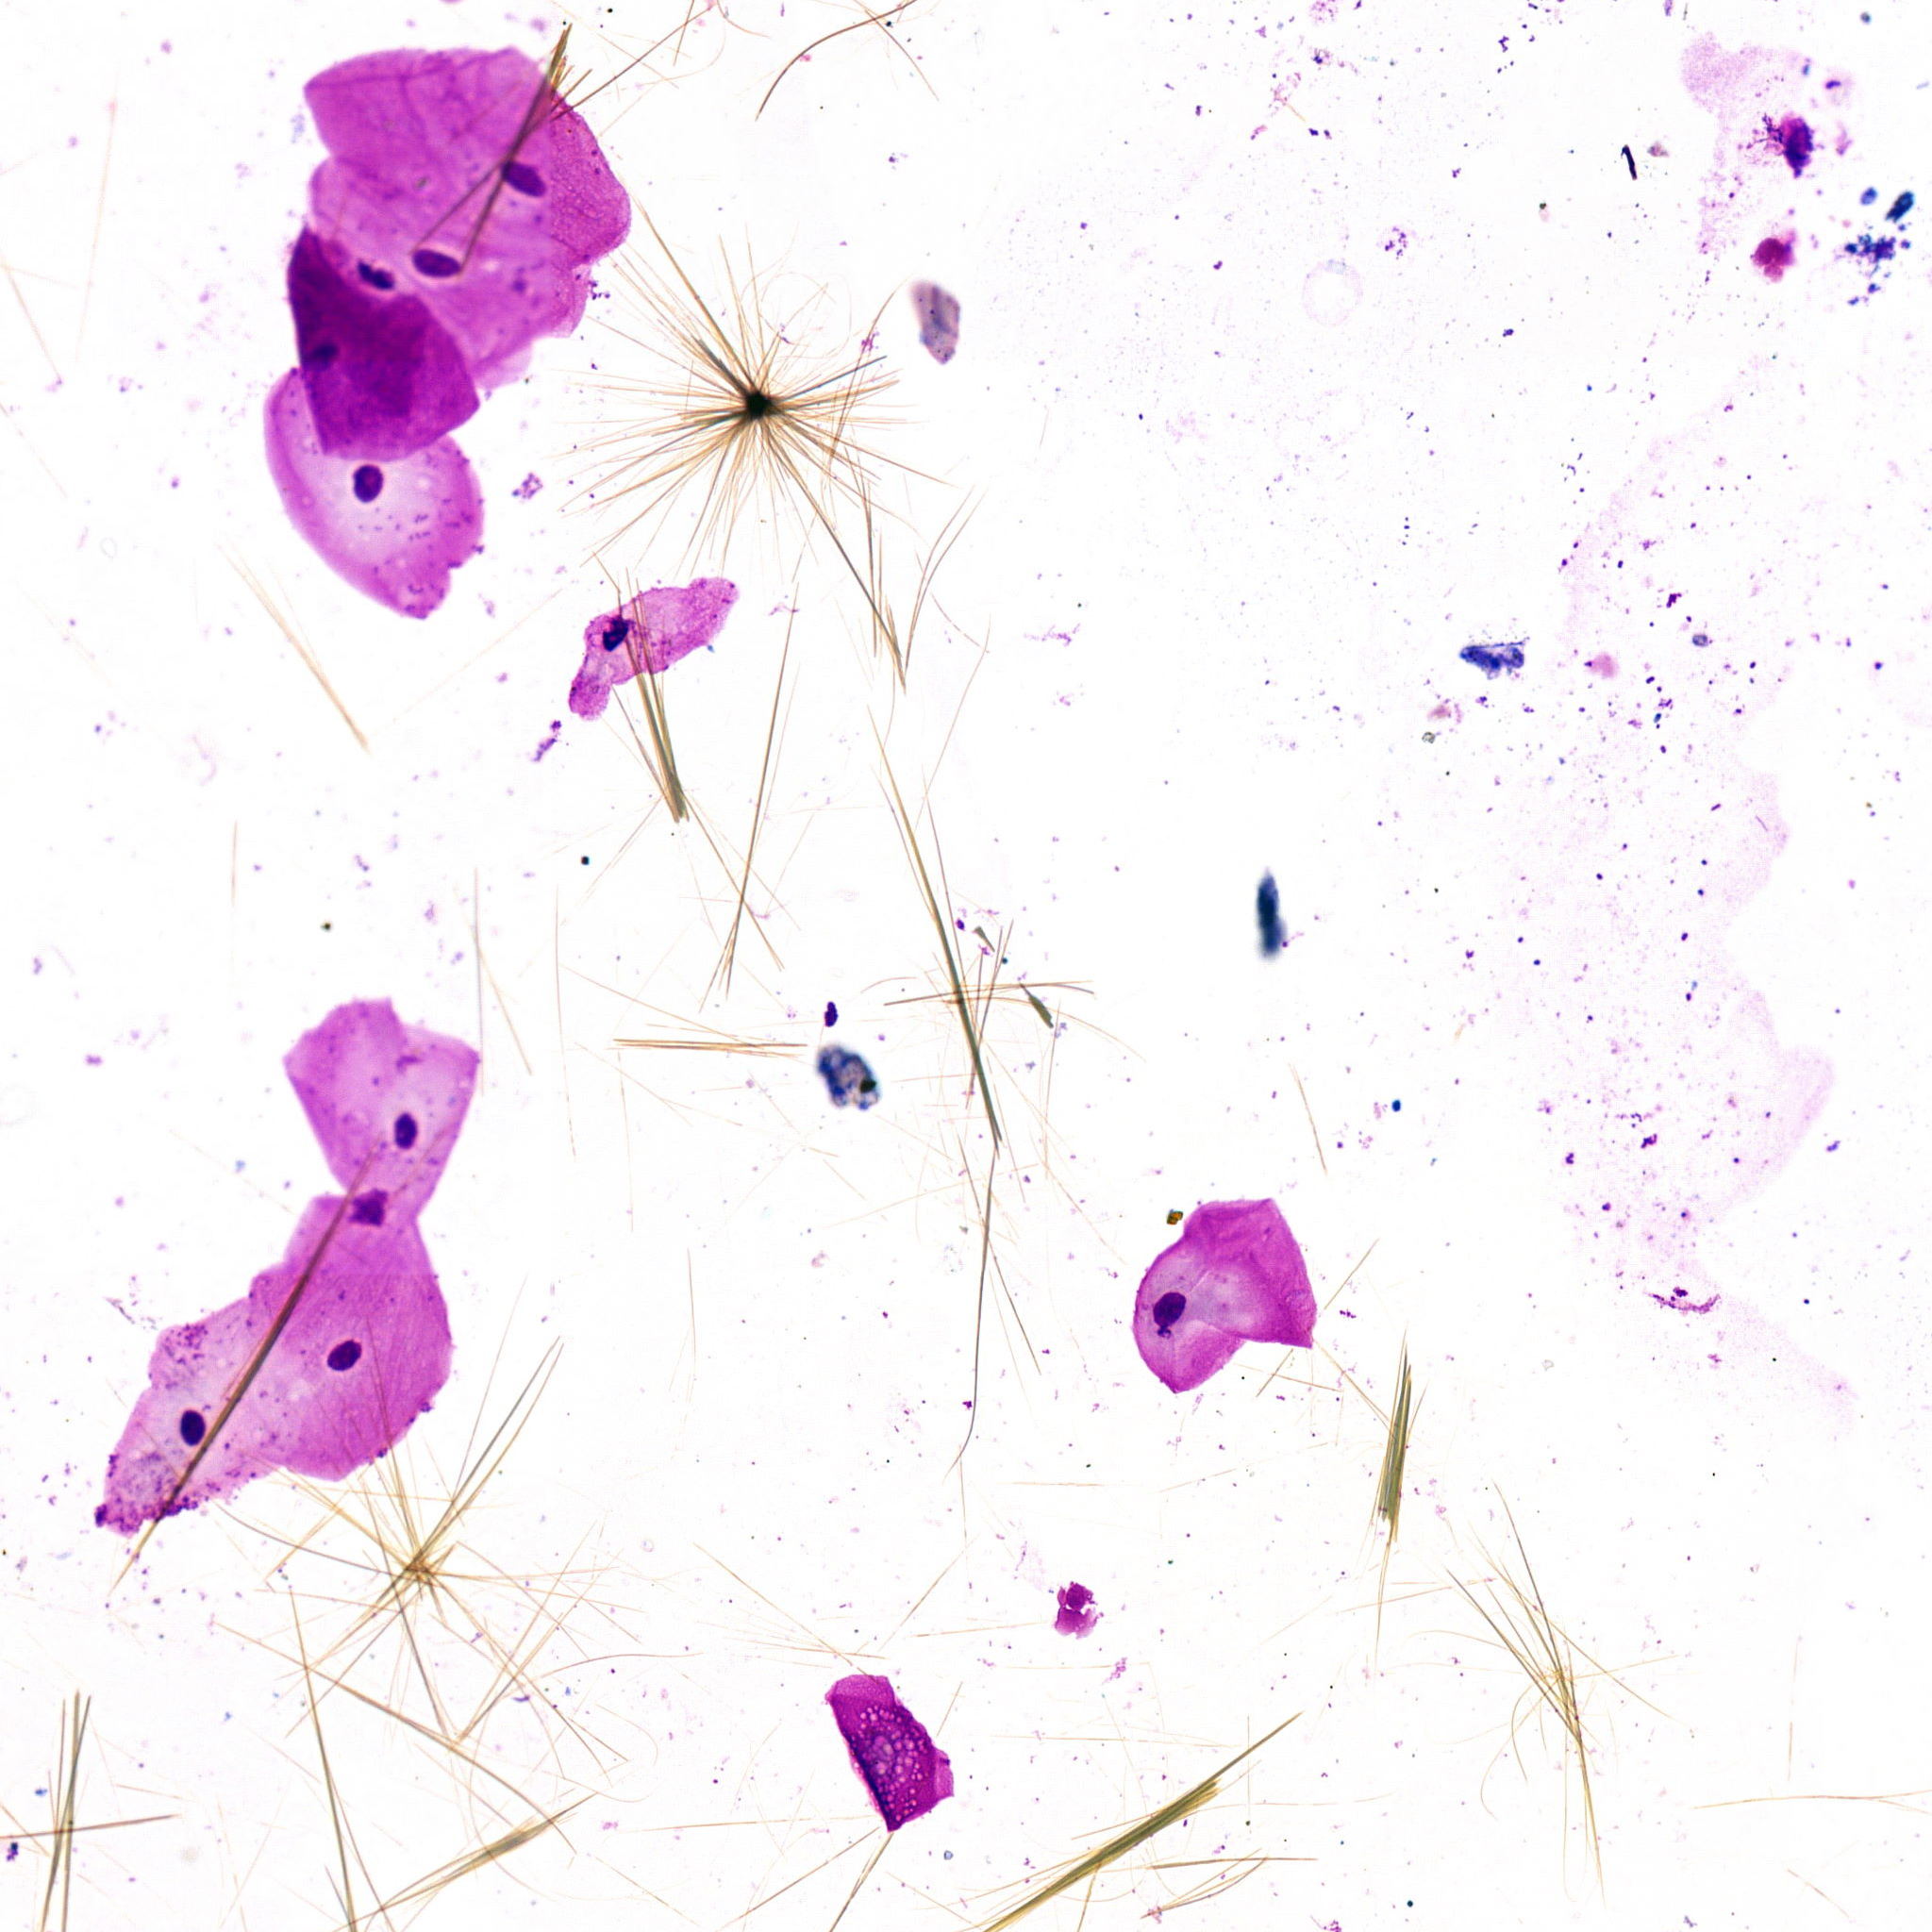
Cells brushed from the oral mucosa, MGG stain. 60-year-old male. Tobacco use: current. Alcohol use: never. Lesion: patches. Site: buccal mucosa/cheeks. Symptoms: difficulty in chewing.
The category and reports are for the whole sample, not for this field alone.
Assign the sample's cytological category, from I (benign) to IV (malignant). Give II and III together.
Category I: benign squamous cells without atypia.
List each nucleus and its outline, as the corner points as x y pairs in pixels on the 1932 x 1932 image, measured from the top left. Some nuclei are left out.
Nucleus at [503 165 503 178 508 186 534 195 543 194 545 181 534 169 513 162 505 162]
Nucleus at [413 253 413 266 423 275 441 277 452 275 458 270 459 262 454 257 445 253 428 250 416 250]
Nucleus at [305 358 305 368 307 370 321 370 325 368 331 361 334 357 334 349 332 347 319 347 309 352]
Nucleus at [353 473 356 498 363 504 375 502 380 496 384 487 382 469 377 465 368 464 358 466]
Nucleus at [604 632 606 646 608 652 612 652 628 638 629 626 623 621 613 620 611 630]
Nucleus at [394 1123 395 1141 398 1147 401 1150 411 1149 415 1145 417 1137 417 1123 414 1118 409 1113 404 1113]
Nucleus at [347 1219 347 1223 359 1224 365 1226 380 1226 386 1220 388 1193 385 1193 385 1191 370 1191 361 1197 353 1199 353 1214]
Nucleus at [1153 1309 1155 1323 1161 1329 1168 1329 1181 1319 1185 1309 1185 1301 1179 1292 1171 1291 1164 1294 1156 1303]
Nucleus at [327 1356 327 1367 333 1372 339 1372 349 1369 357 1361 362 1347 357 1341 348 1340 333 1348]
Nucleus at [180 1420 180 1432 185 1442 190 1445 197 1444 204 1438 205 1434 203 1415 198 1410 187 1409]
Original report on the patient: Normal.
Later read of this slide: NILM.